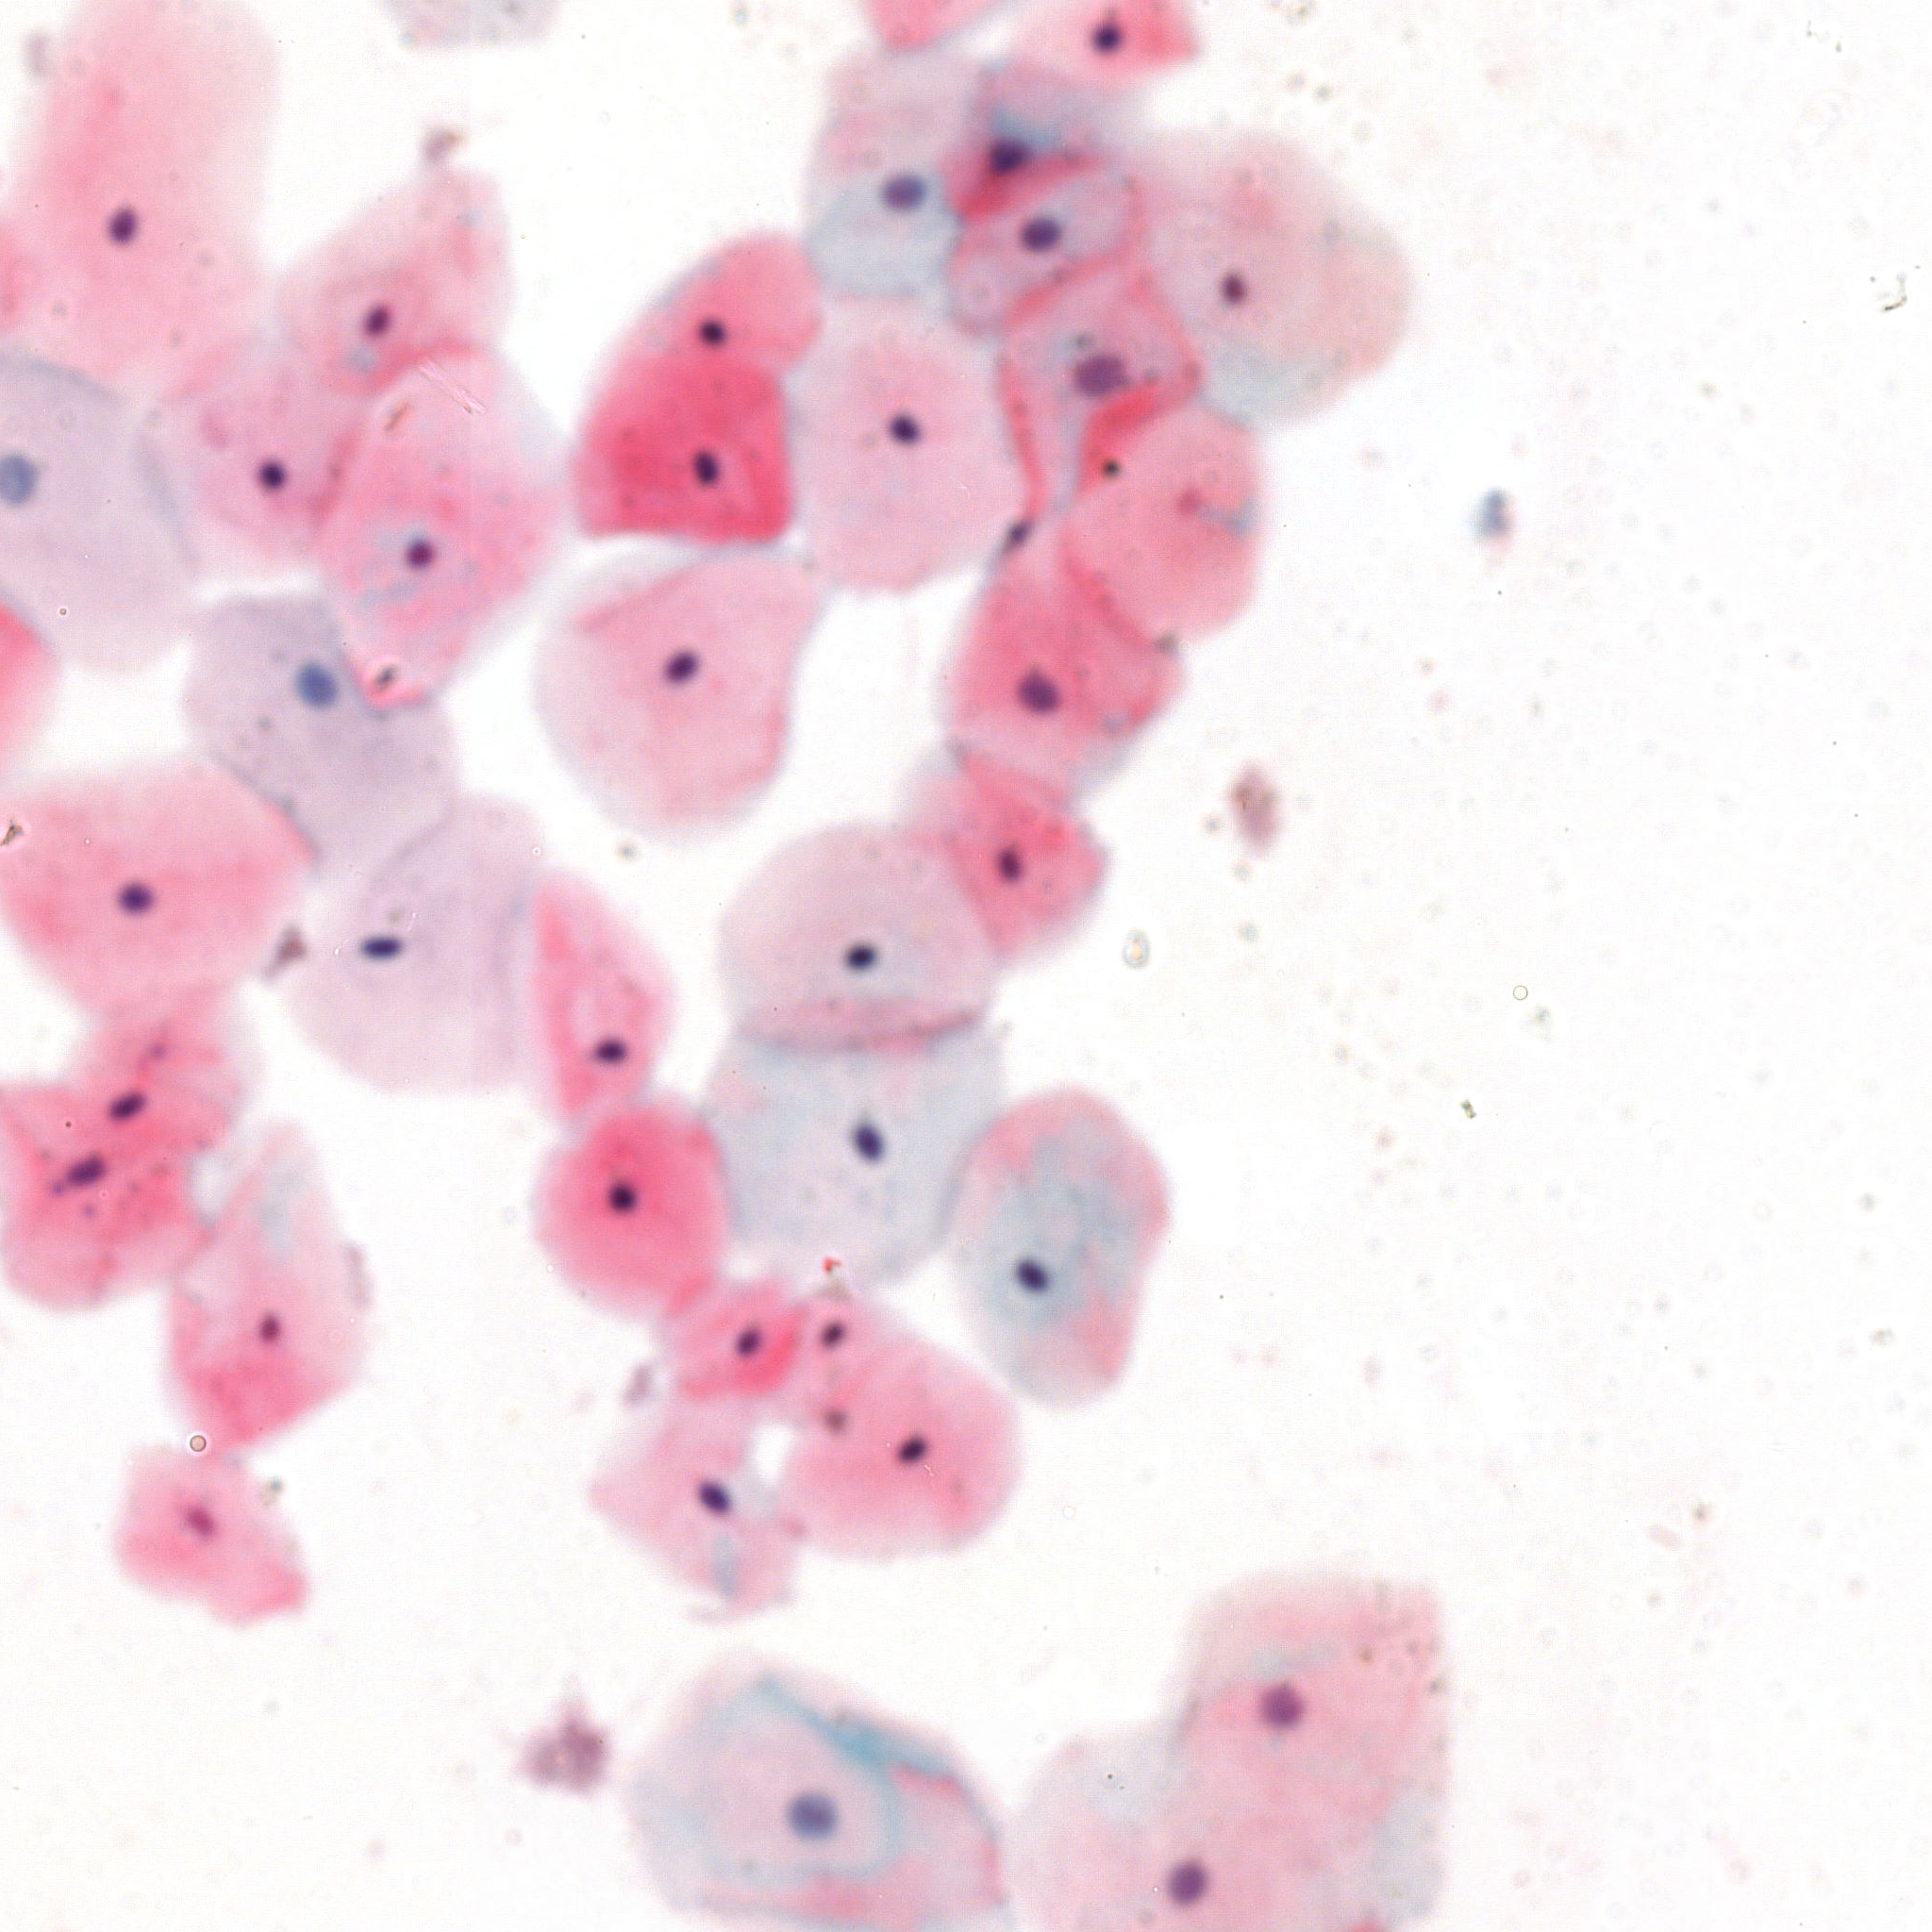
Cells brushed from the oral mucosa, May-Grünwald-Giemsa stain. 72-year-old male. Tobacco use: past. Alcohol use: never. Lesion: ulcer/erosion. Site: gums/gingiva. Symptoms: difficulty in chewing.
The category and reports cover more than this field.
Cytological category of the sample: I of IV, normal or benign squamous epithelial cells, no cytological atypia.
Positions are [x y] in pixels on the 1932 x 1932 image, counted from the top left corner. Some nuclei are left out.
Nuclei: [1107 37]; [1009 158]; [905 192]; [123 224]; [1041 234]; [1235 288]; [379 316]; [712 331]; [1098 375]; [905 428]; [706 469]; [272 474]; [17 479]; [1191 502]; [420 554]; [681 666]; [316 687]; [1040 693]; [1009 864]; [136 897]; [383 948]; [862 957]; [610 1049]; [128 1105]; [869 1145]; [86 1170]; [623 1197]; [1033 1276]; [271 1330]; [834 1336]; [748 1341]; [913 1449]; [715 1497]; [200 1519]; [1284 1707]; [813 1818]; [1188 1882]
Patient's initial cytology report: Normal.
Review of this slide: NILM.